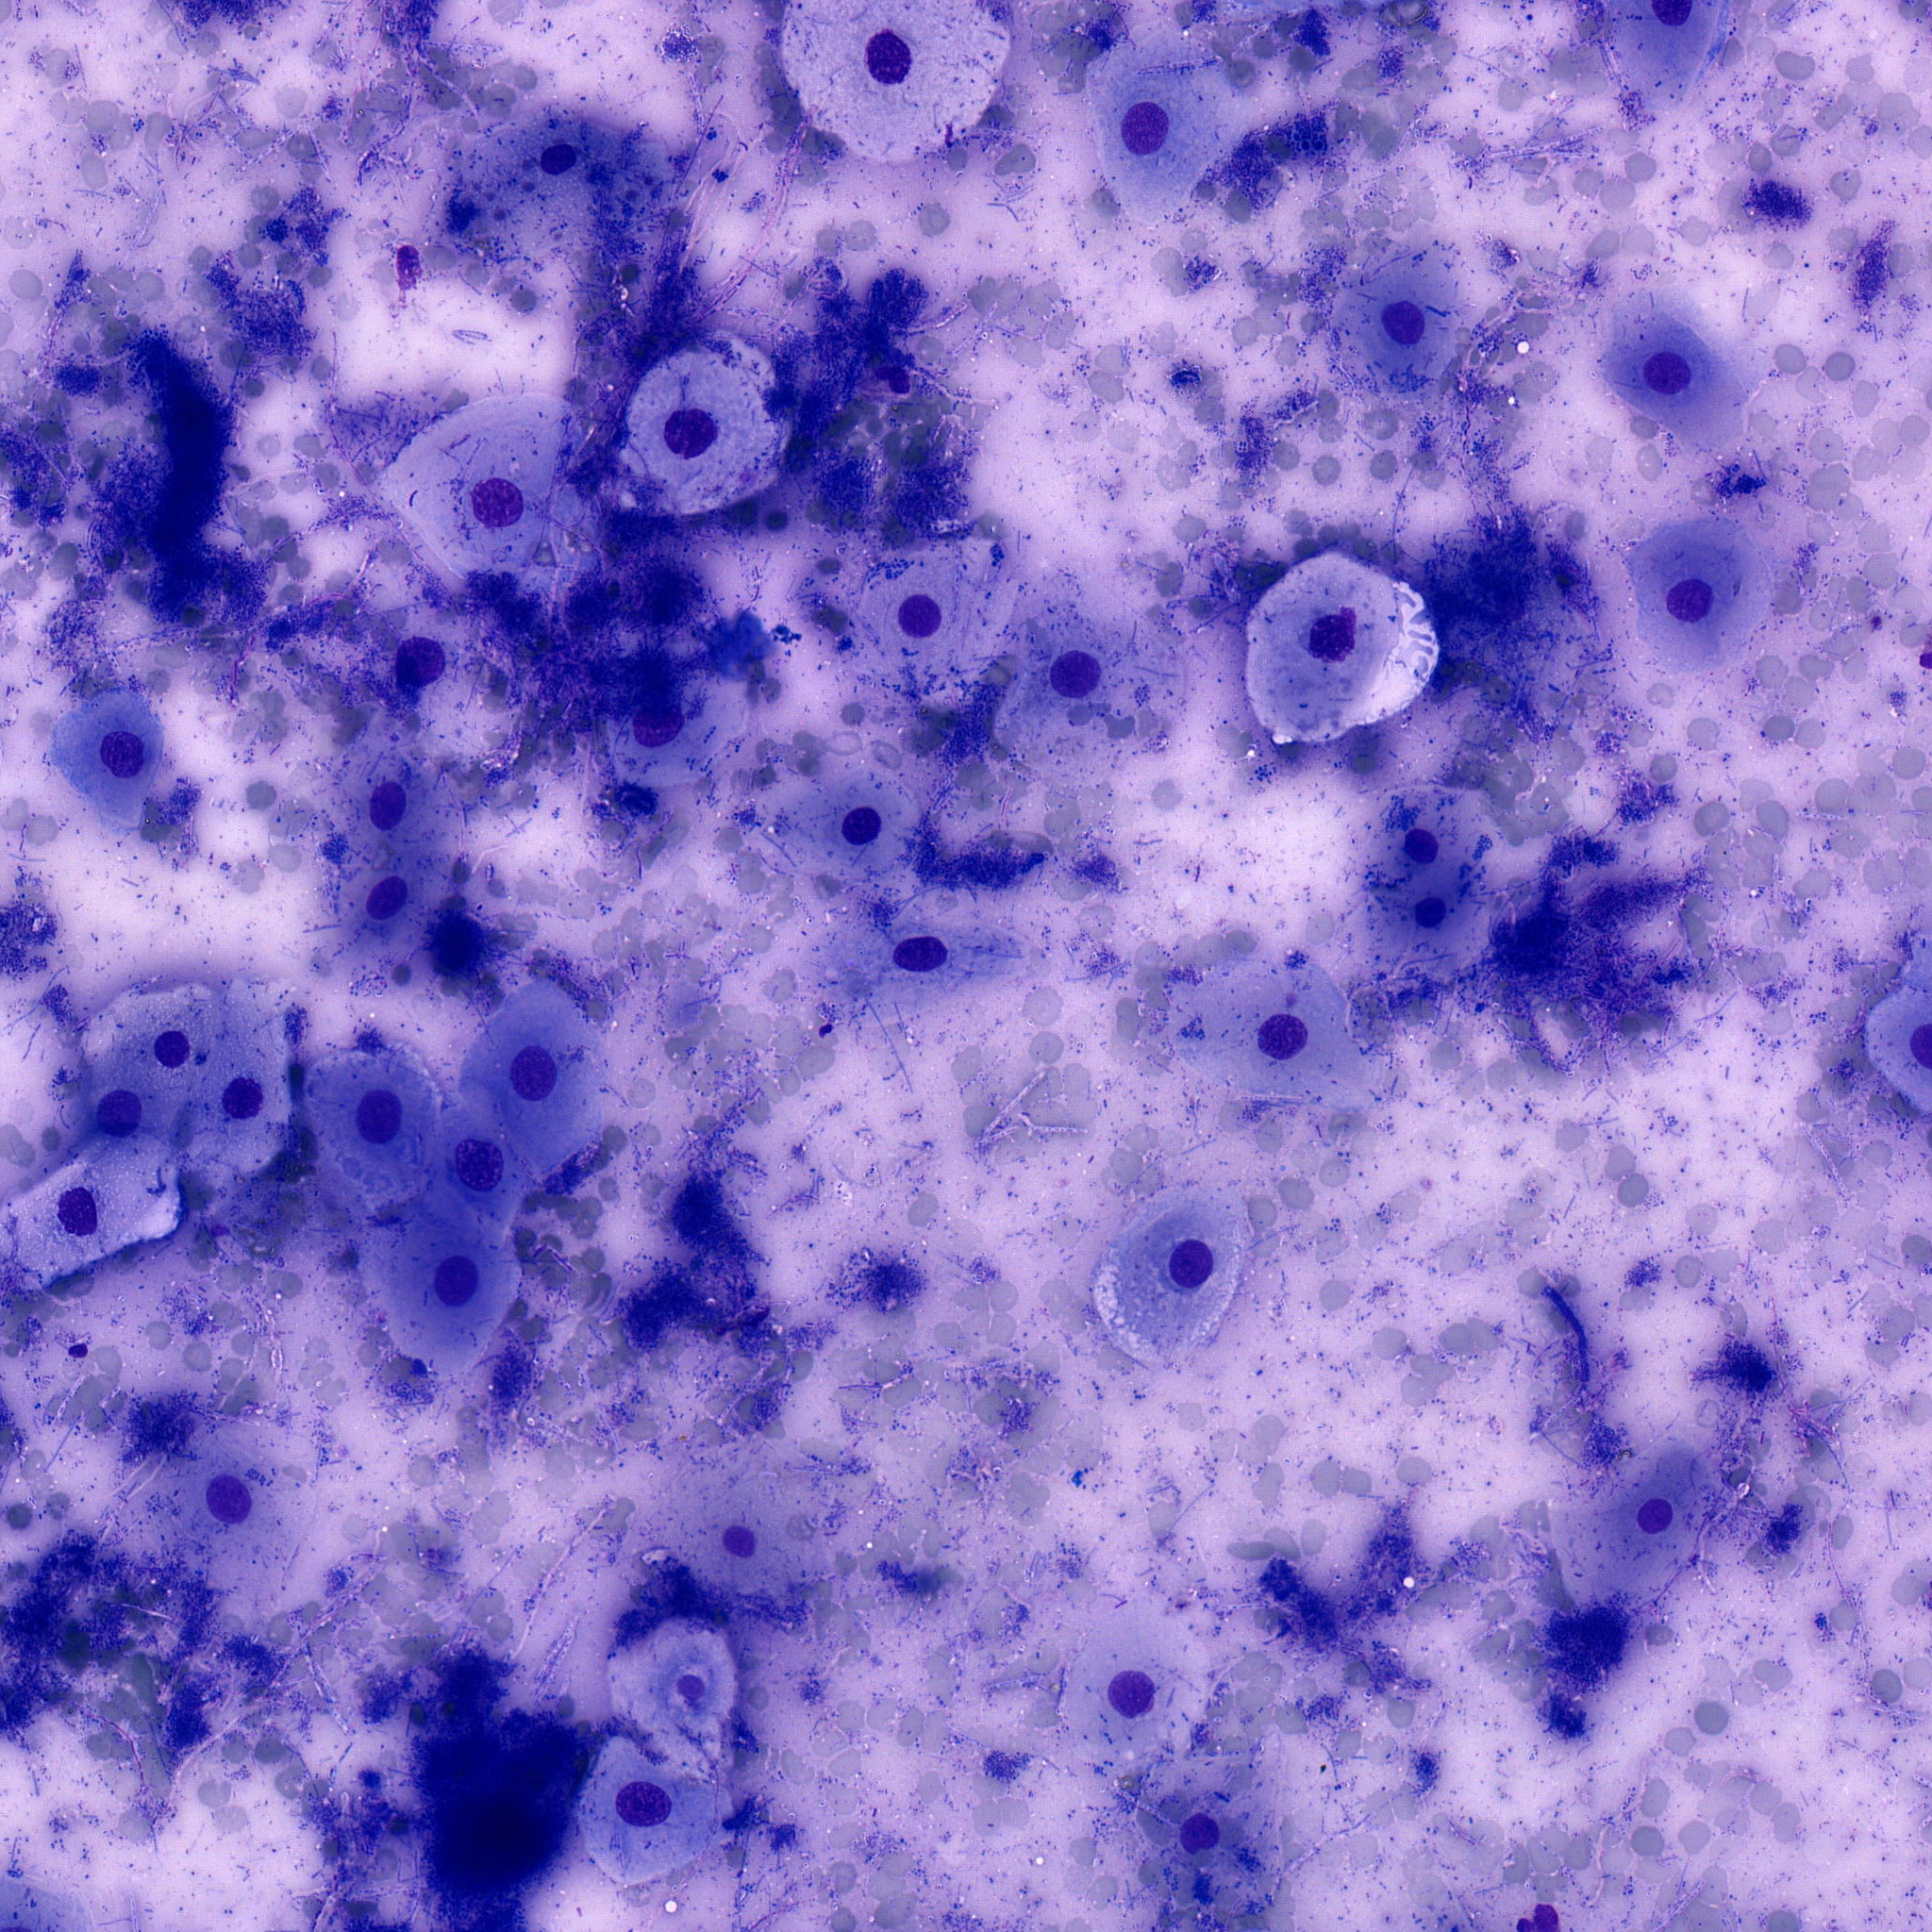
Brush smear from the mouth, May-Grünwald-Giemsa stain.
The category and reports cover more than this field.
Cytological category of the sample: I of IV, normal or benign squamous epithelial cells, no cytological atypia.
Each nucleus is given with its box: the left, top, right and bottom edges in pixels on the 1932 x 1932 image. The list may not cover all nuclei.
Nuclei: left=864, top=30, right=911, bottom=84; left=1120, top=101, right=1167, bottom=155; left=1379, top=300, right=1424, bottom=344; left=1641, top=350, right=1690, bottom=394; left=663, top=407, right=717, bottom=458; left=470, top=477, right=523, bottom=527; left=1666, top=577, right=1711, bottom=622; left=897, top=594, right=941, bottom=637; left=1307, top=608, right=1355, bottom=662; left=393, top=635, right=444, bottom=692; left=1048, top=650, right=1100, bottom=697; left=631, top=701, right=682, bottom=745; left=100, top=731, right=142, bottom=777; left=369, top=781, right=406, bottom=830; left=841, top=807, right=880, bottom=844; left=1403, top=827, right=1437, bottom=863; left=365, top=875, right=407, bottom=919; left=1412, top=895, right=1445, bottom=927; left=893, top=938, right=946, bottom=973; left=1256, top=1012, right=1307, bottom=1059; left=153, top=1030, right=190, bottom=1068; left=509, top=1044, right=557, bottom=1100; left=221, top=1076, right=262, bottom=1119; left=95, top=1089, right=141, bottom=1136; left=355, top=1090, right=401, bottom=1141; left=454, top=1139, right=502, bottom=1191; left=57, top=1187, right=96, bottom=1236; left=1167, top=1238, right=1213, bottom=1290; left=434, top=1256, right=477, bottom=1307; left=205, top=1474, right=251, bottom=1524; left=1636, top=1498, right=1672, bottom=1533; left=678, top=1676, right=704, bottom=1699; left=1106, top=1669, right=1154, bottom=1716; left=614, top=1780, right=671, bottom=1825; left=1179, top=1813, right=1218, bottom=1851
Patient's initial cytology report: Normal.
Review of this slide: NILM (glandular cells).